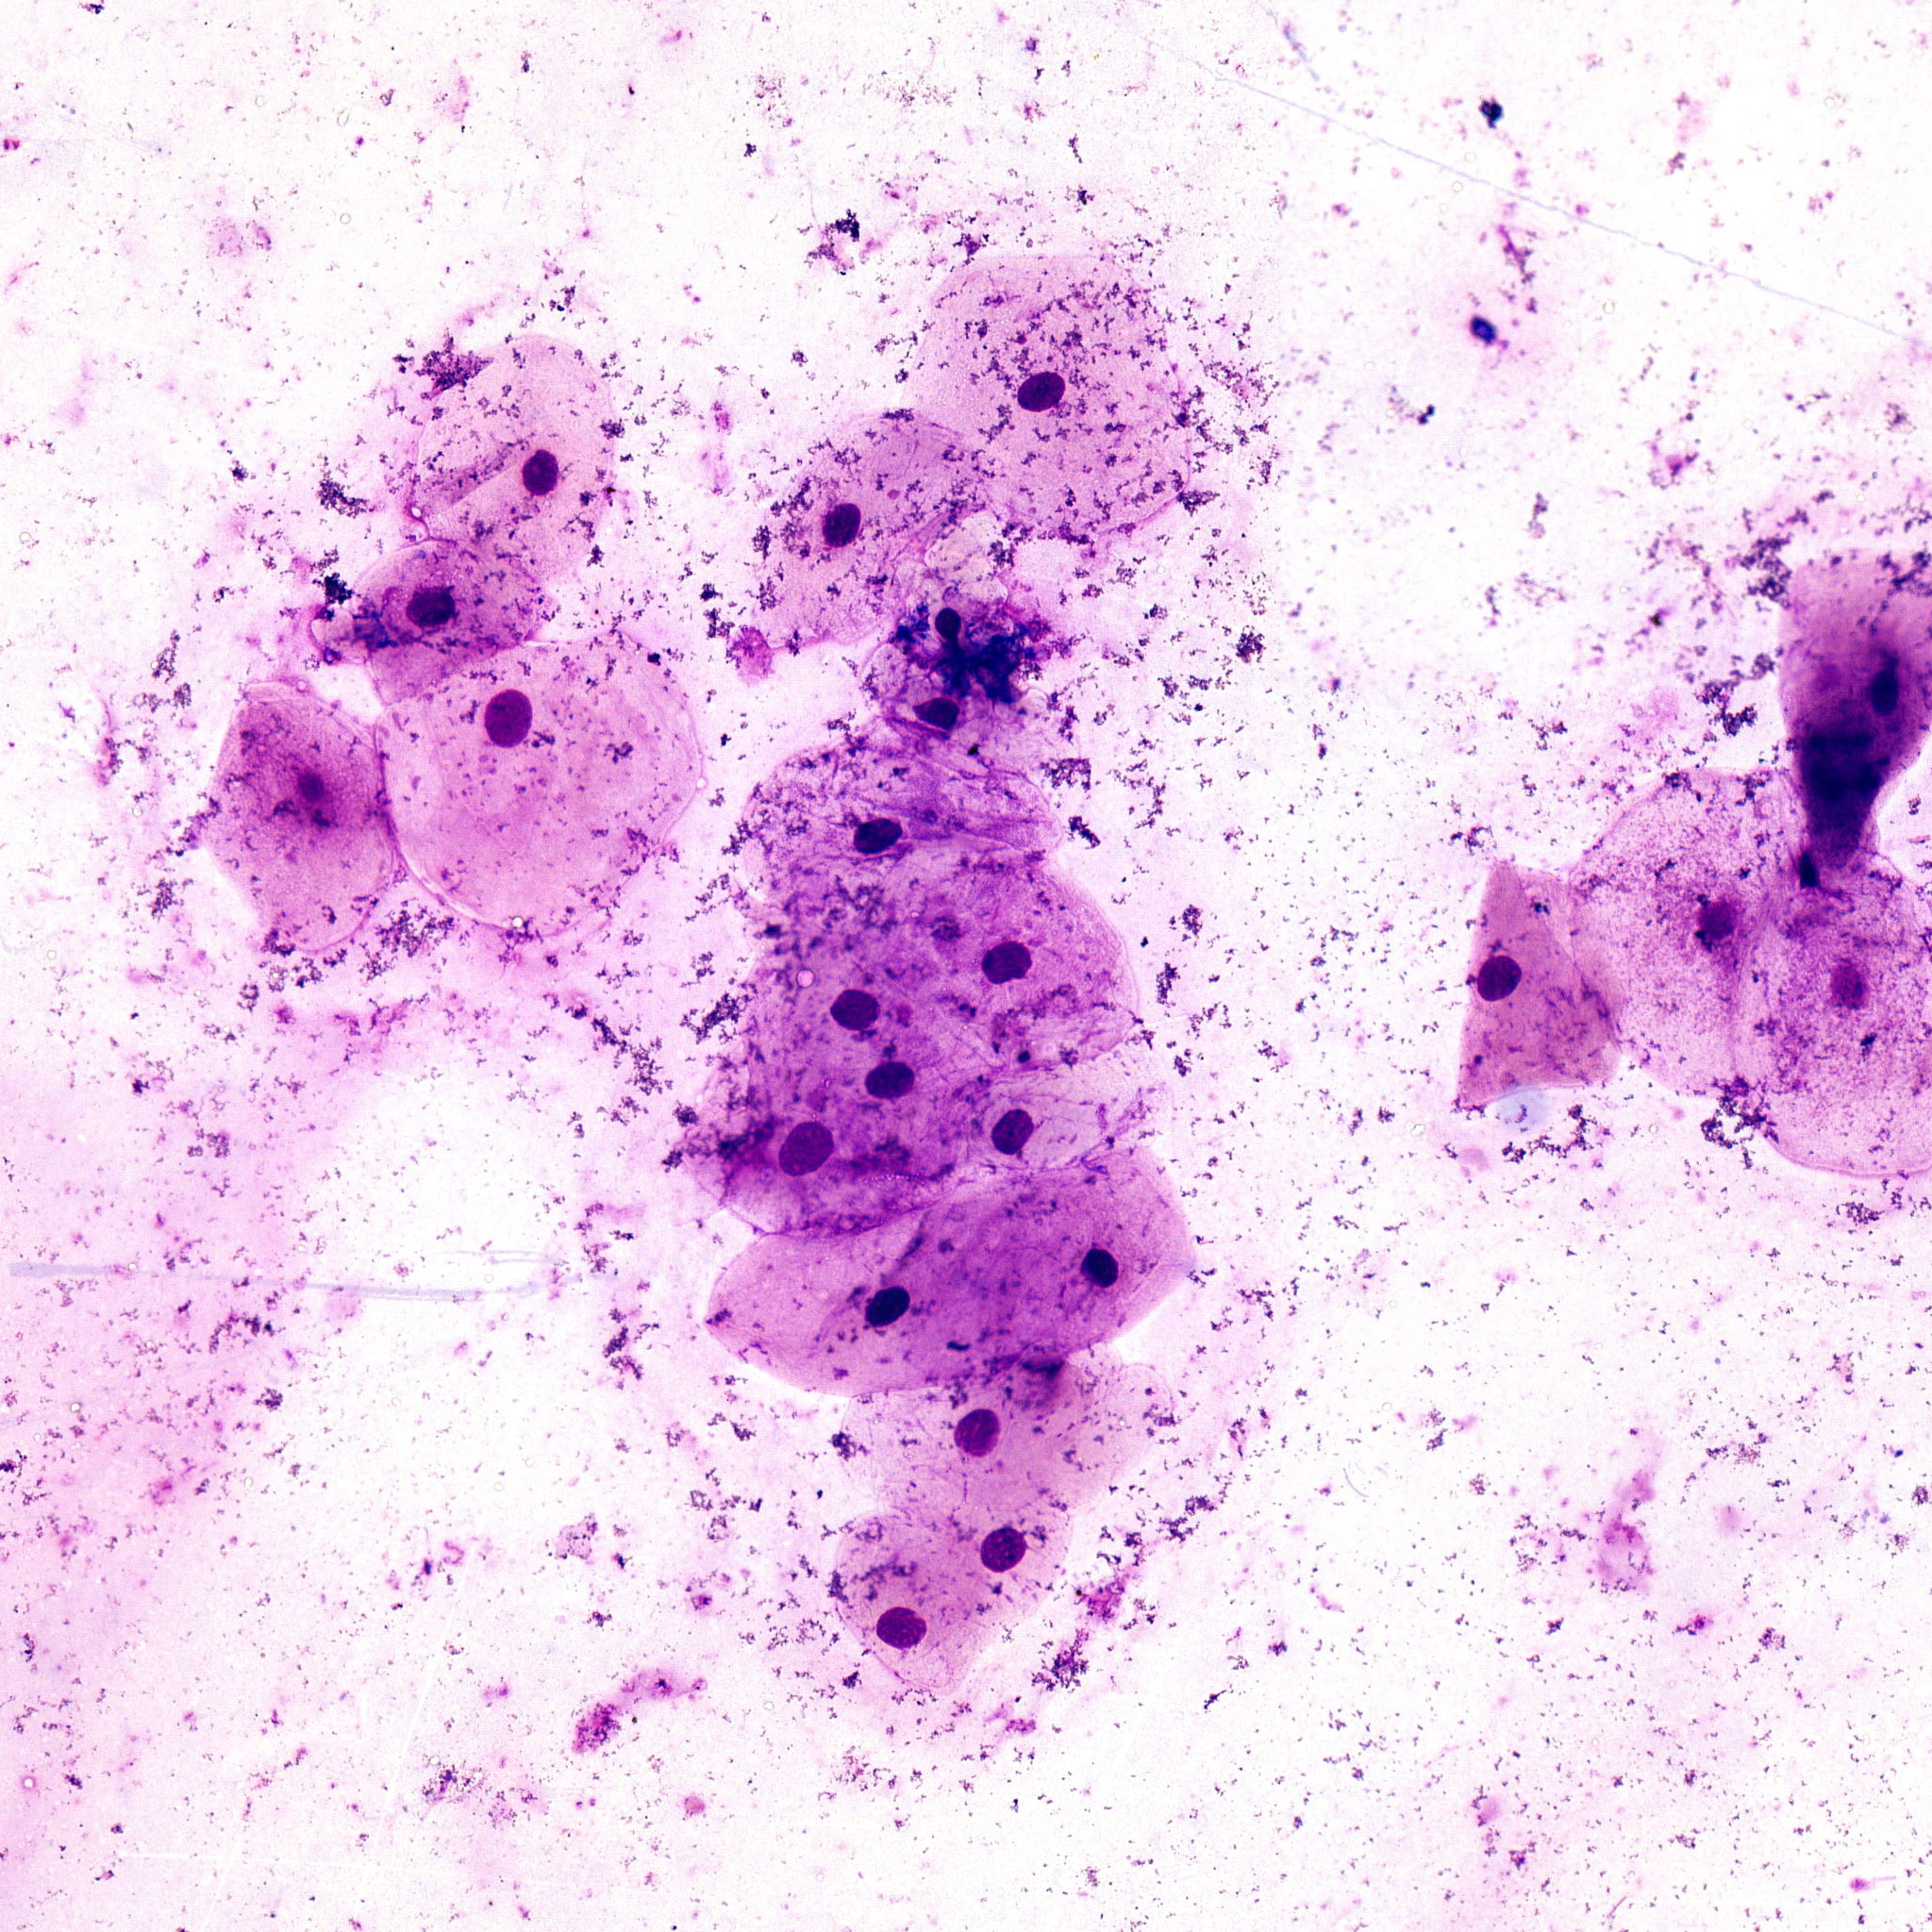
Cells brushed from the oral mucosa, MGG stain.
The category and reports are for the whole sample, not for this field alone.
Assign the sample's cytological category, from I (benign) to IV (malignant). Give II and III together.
Category I: benign squamous cells without atypia.
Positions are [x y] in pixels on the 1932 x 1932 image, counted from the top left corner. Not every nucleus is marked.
Nuclei: [1041 391]; [540 472]; [842 525]; [431 607]; [948 623]; [1884 692]; [935 714]; [508 717]; [311 787]; [878 837]; [1718 921]; [1007 962]; [1500 978]; [1850 988]; [857 1010]; [890 1081]; [1014 1131]; [807 1149]; [1099 1268]; [888 1306]; [977 1433]; [1003 1549]; [902 1628]
Original report on the patient: Mucous extravasation cyst.
Later read of this slide: Normal.